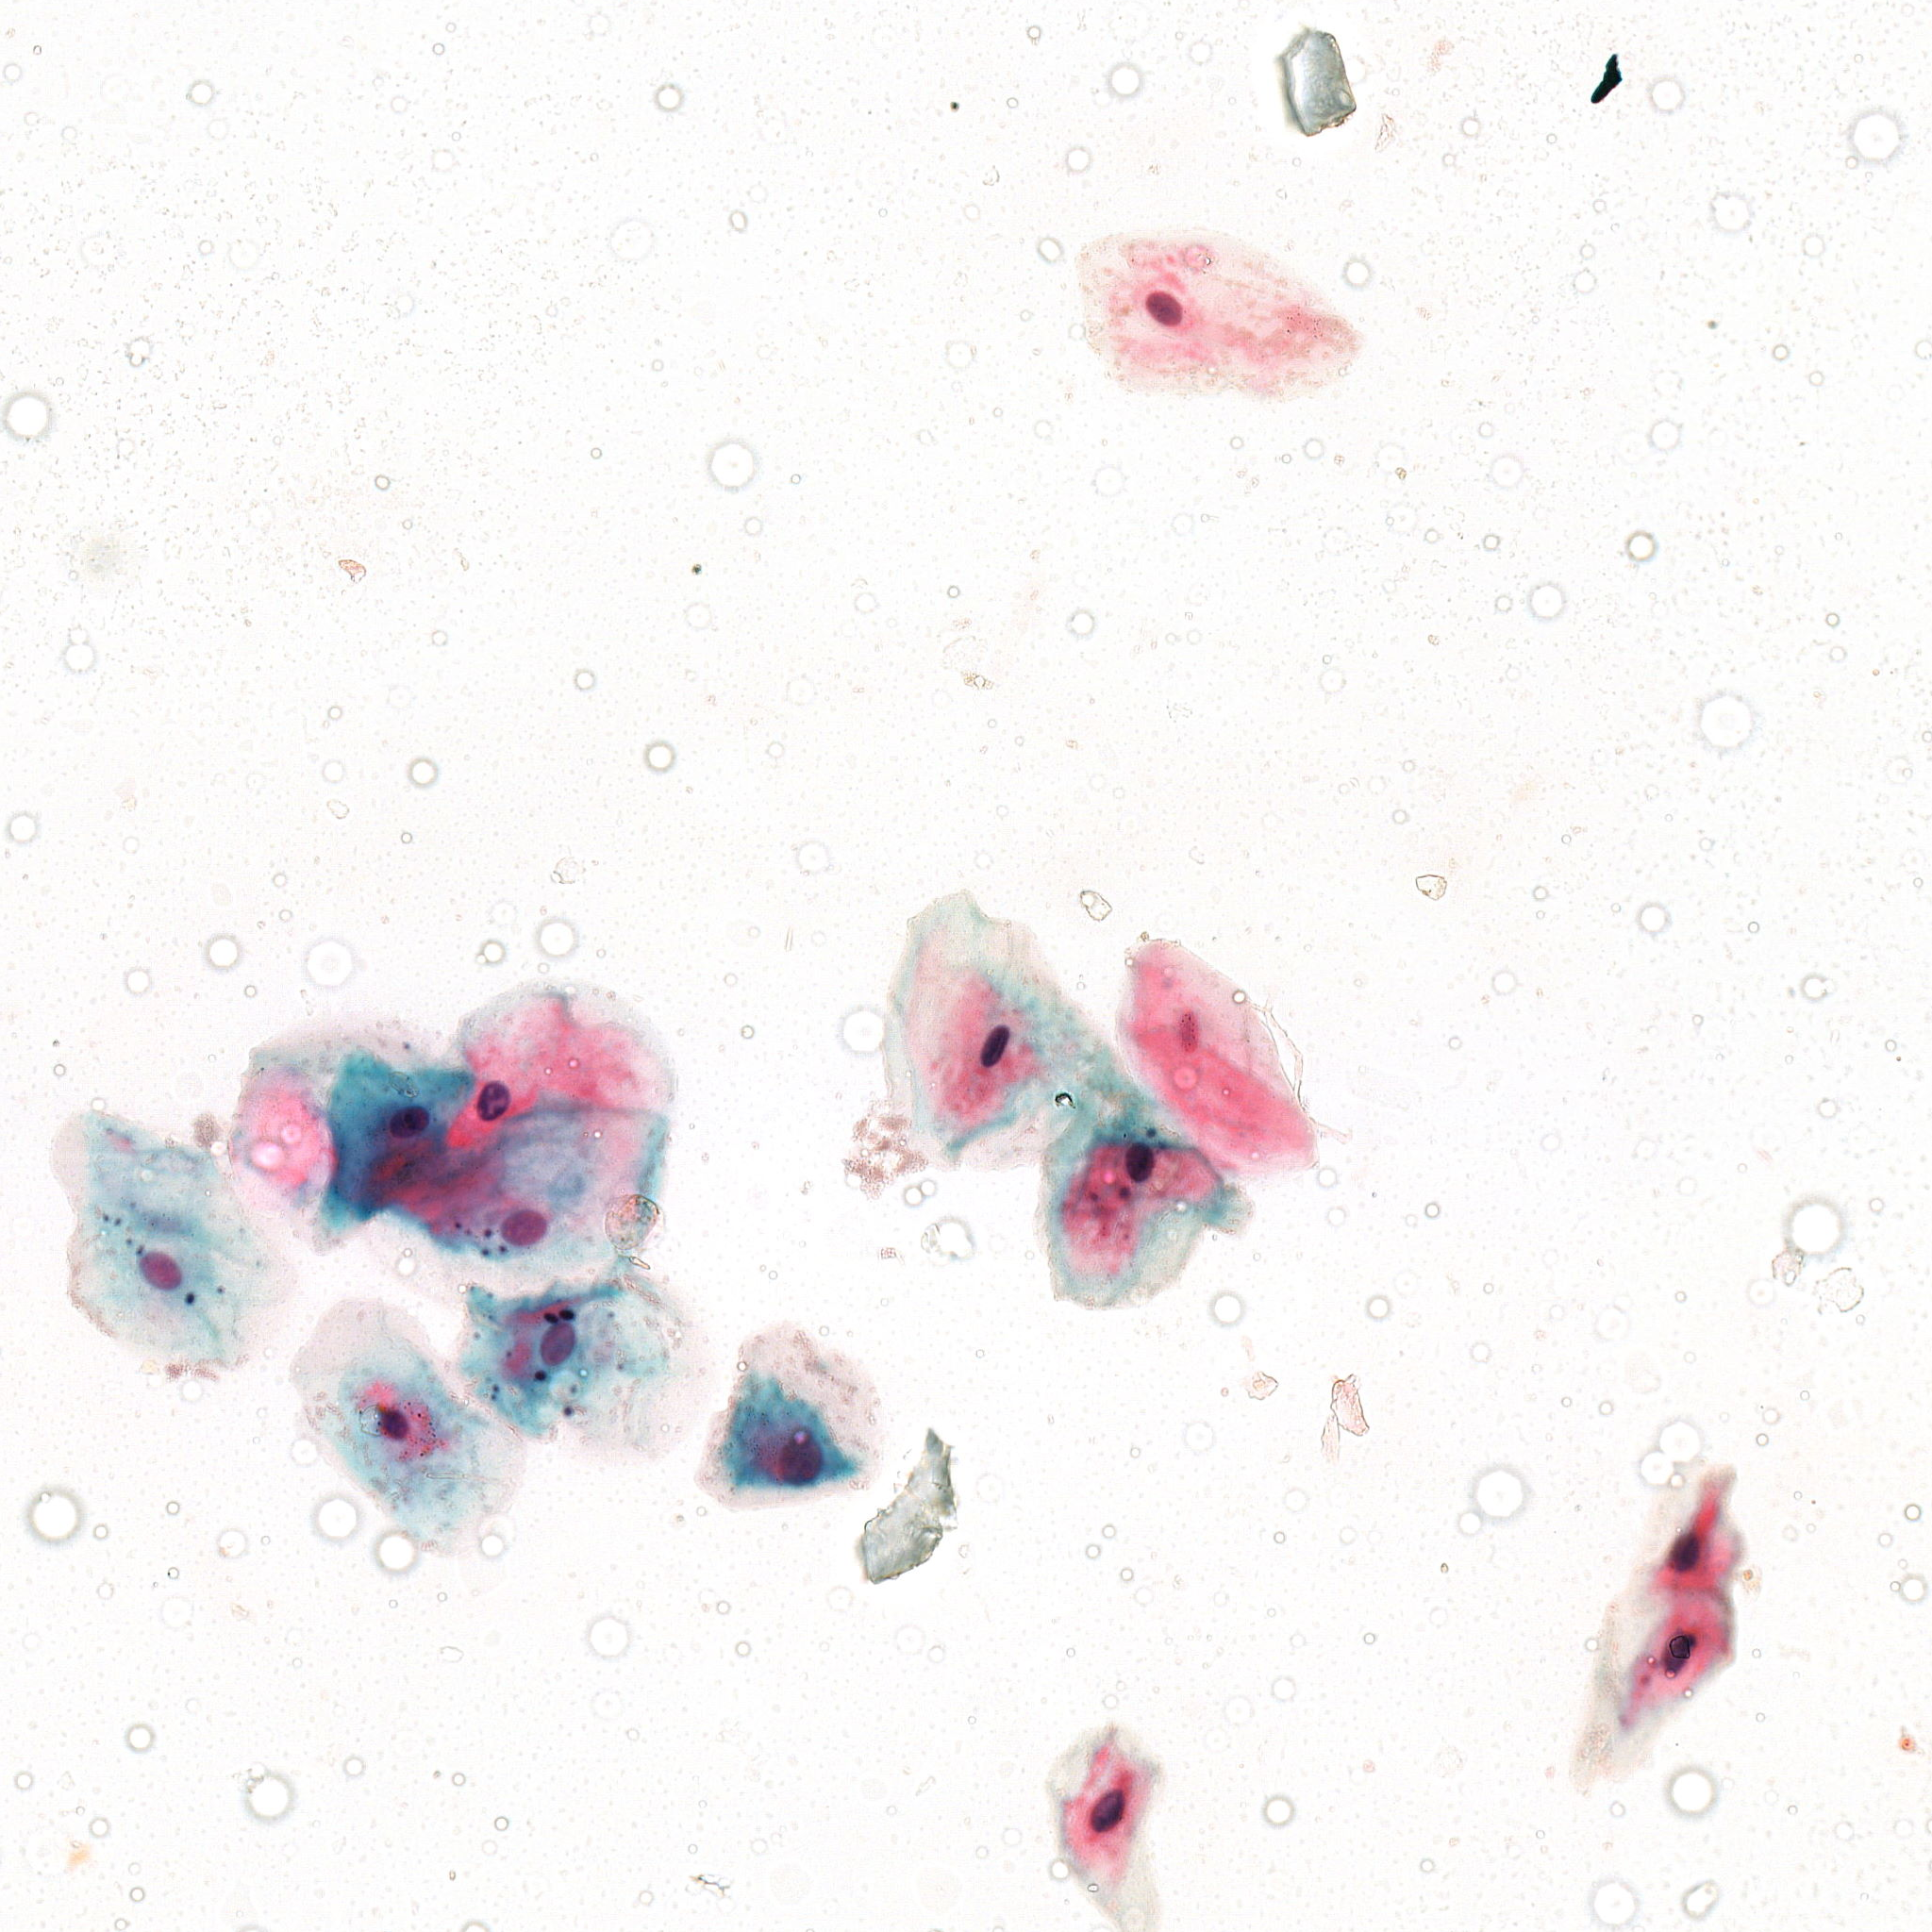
Oral exfoliative cytology (brush sample), Papanicolaou stain.
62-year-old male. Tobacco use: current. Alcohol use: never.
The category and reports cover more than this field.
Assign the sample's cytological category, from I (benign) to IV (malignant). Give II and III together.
Category I: benign squamous cells without atypia.
First report, for the patient: Normal.
Second report, for this slide: NILM.
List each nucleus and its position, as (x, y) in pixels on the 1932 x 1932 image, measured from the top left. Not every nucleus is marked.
Nuclei: (1164, 308); (995, 1046); (493, 1101); (409, 1123); (1140, 1162); (525, 1228); (162, 1271); (557, 1344); (394, 1424); (799, 1456); (1685, 1552); (1680, 1652); (1107, 1811)